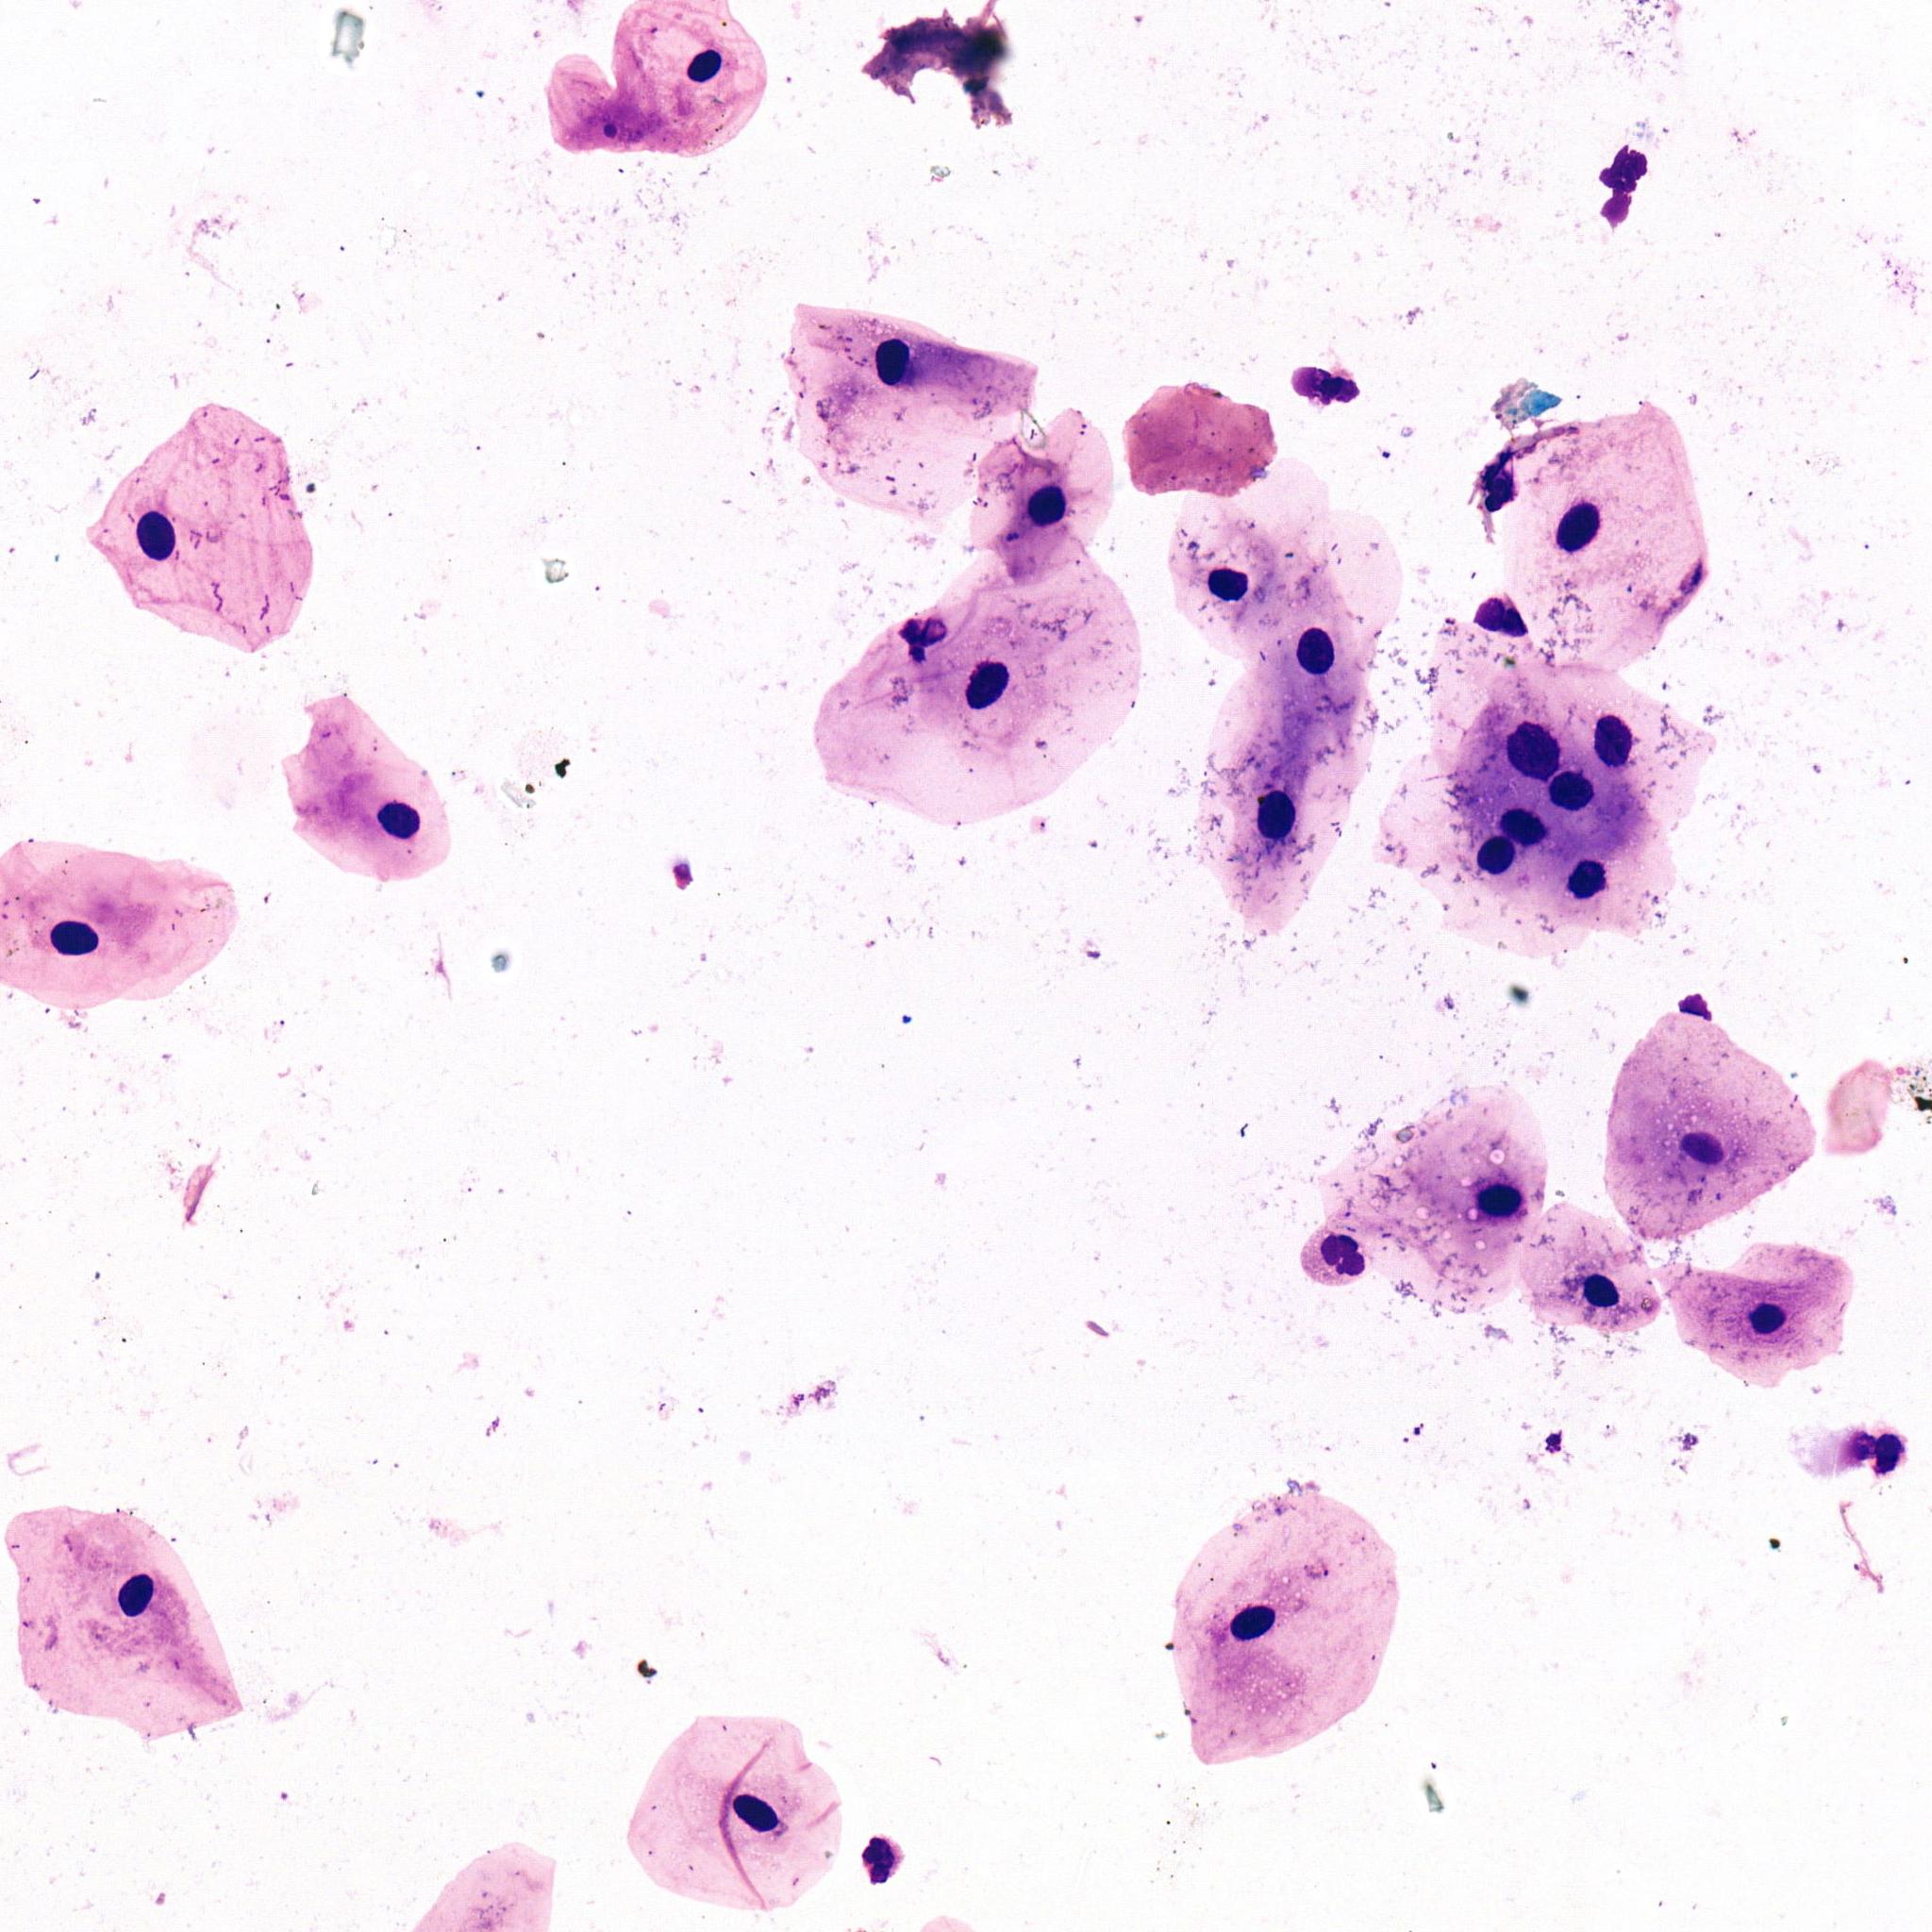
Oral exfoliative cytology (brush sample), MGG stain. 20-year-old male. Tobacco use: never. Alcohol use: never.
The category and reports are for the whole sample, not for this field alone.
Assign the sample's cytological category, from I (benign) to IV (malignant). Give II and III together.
Category I: benign squamous cells without atypia.
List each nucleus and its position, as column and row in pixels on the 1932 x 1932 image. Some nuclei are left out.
Nuclei: column 704, row 66; column 892, row 362; column 1047, row 506; column 1580, row 526; column 155, row 536; column 1227, row 584; column 1316, row 650; column 988, row 685; column 1615, row 741; column 1532, row 752; column 1572, row 791; column 1277, row 815; column 399, row 820; column 1524, row 827; column 1495, row 855; column 1588, row 880; column 74, row 938; column 1702, row 1148; column 1499, row 1200; column 1600, row 1290; column 1767, row 1318; column 136, row 1596; column 1253, row 1624; column 755, row 1813
Patient's initial cytology report: Normal.
Review of this slide: Normal.